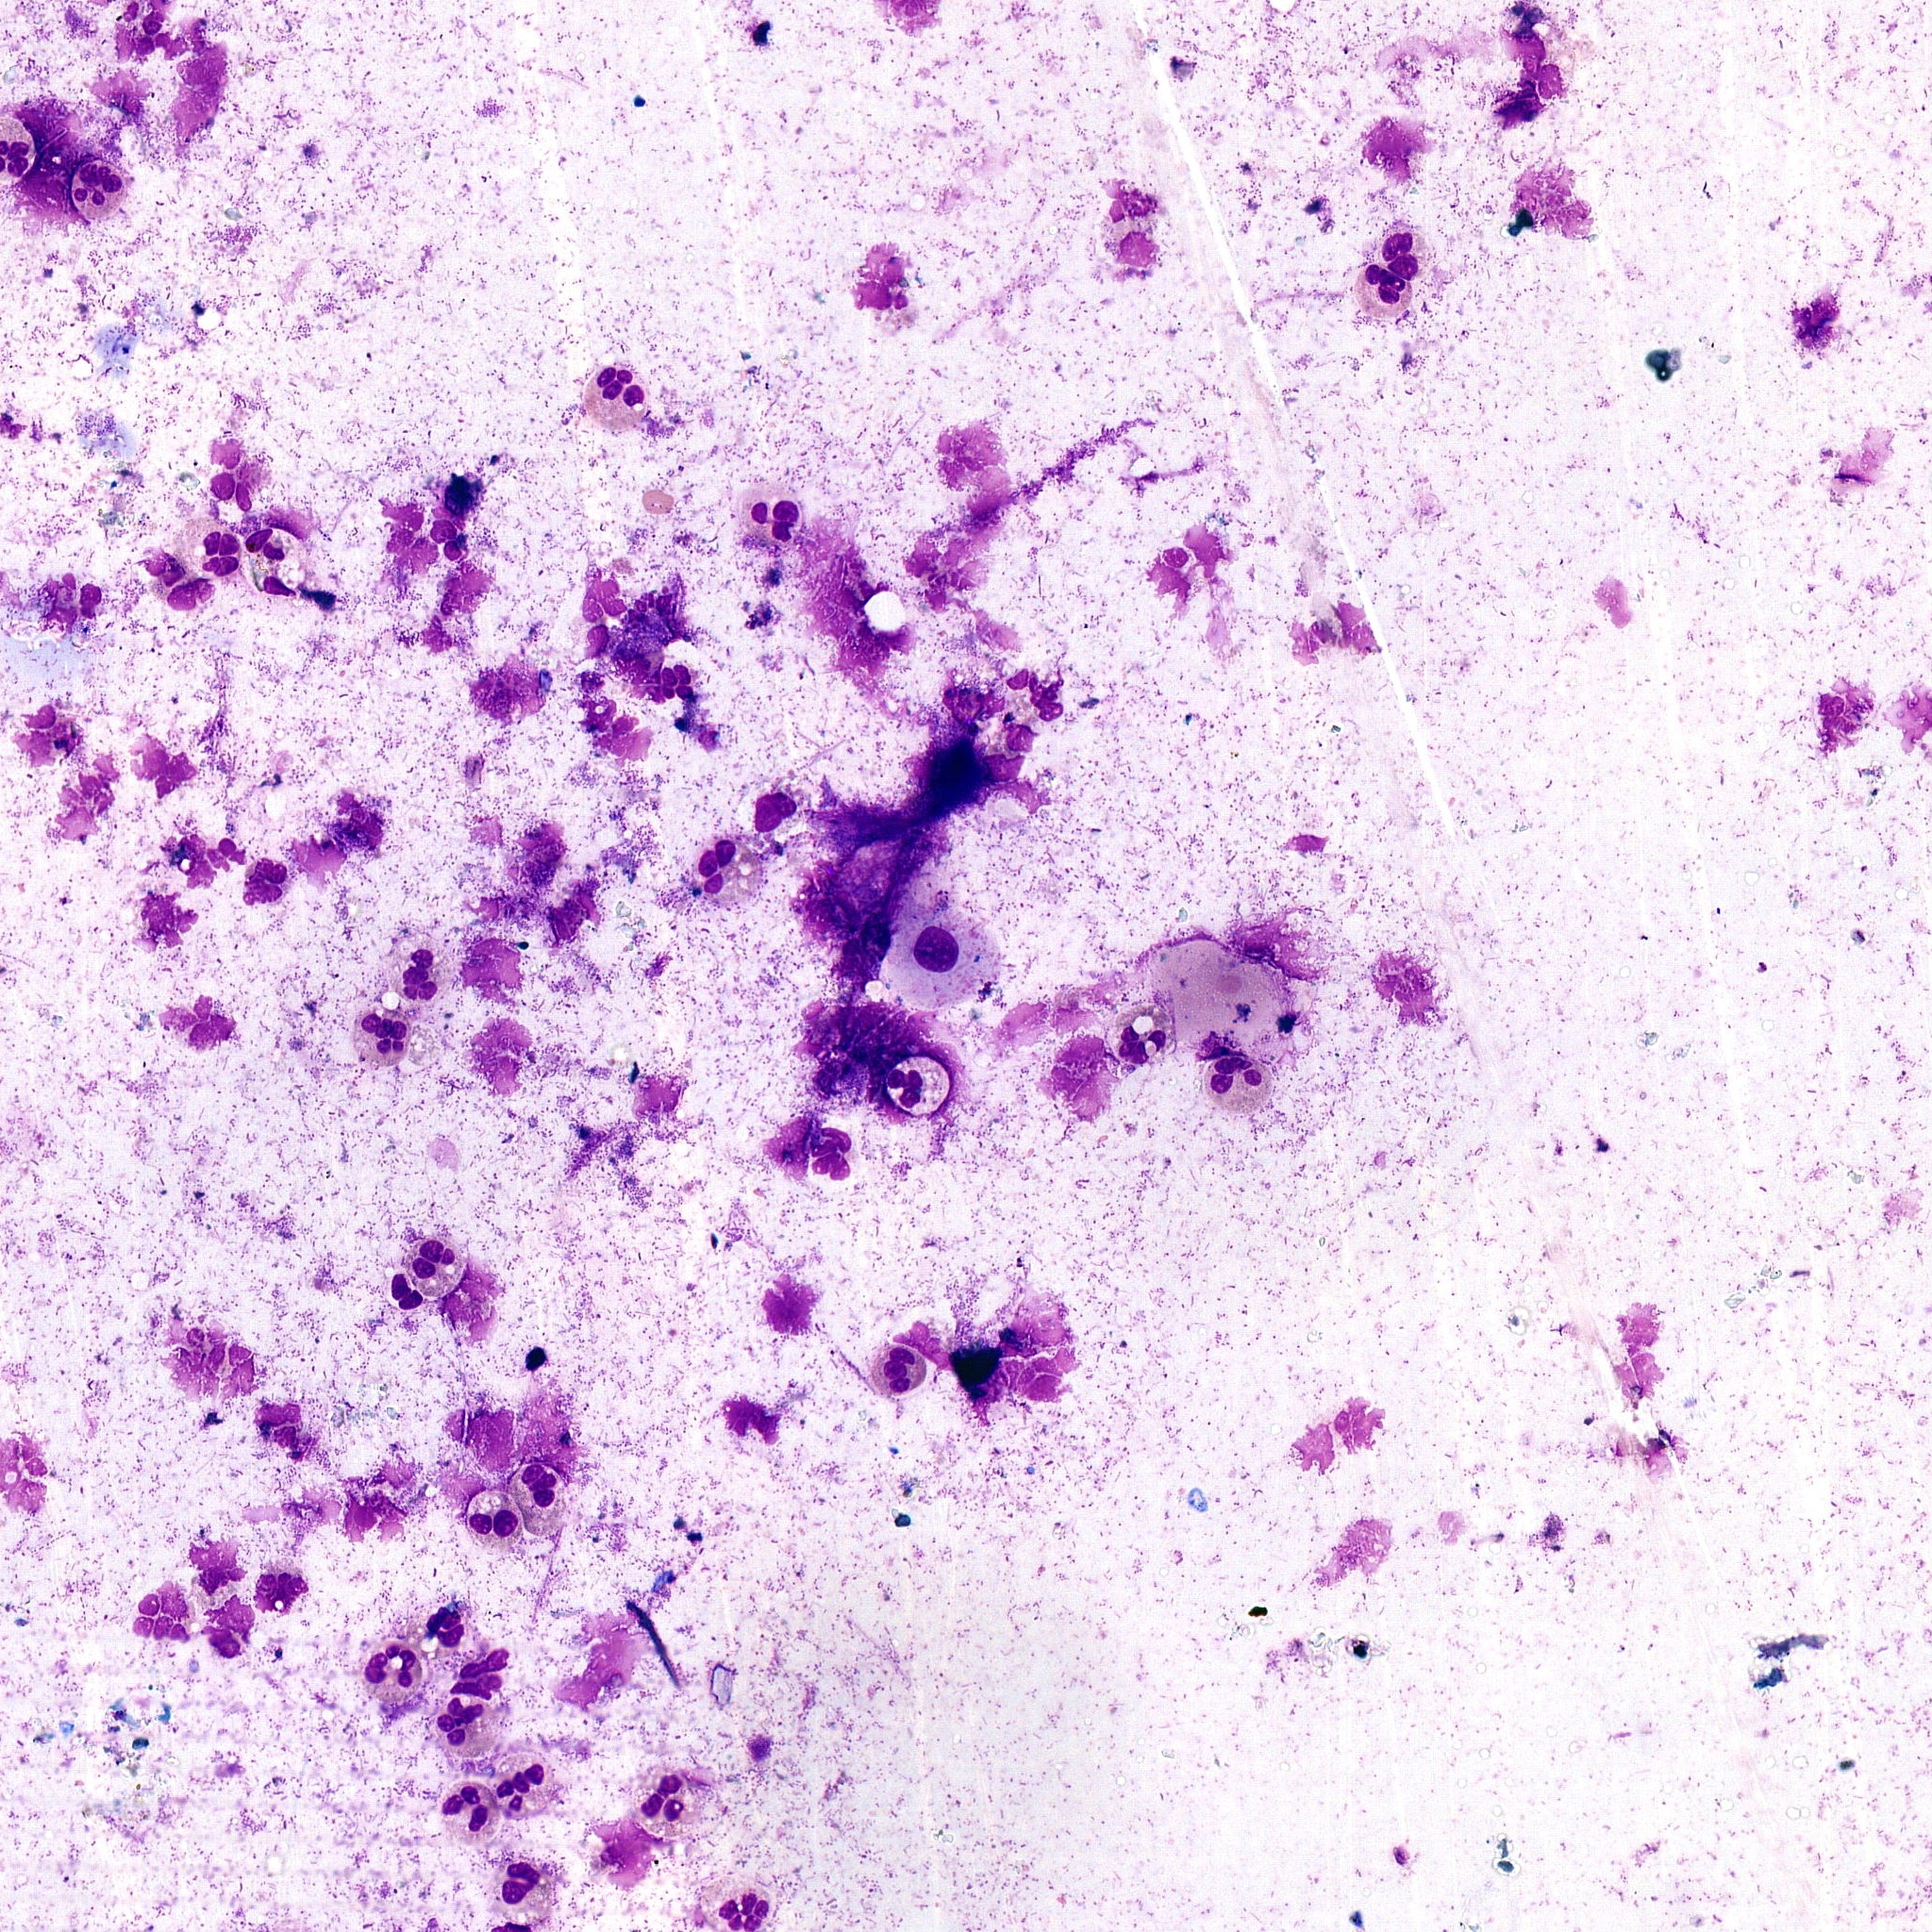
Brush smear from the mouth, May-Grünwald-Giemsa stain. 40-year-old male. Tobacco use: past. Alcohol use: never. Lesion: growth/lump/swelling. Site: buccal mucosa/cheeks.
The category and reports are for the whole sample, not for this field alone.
The sample was graded category I on a scale from I to IV: normal or benign squamous epithelial cells, no cytological atypia.
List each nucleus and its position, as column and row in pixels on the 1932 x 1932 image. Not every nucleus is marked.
1. Nucleus: column 935, row 949
Original report on the patient: Normal.
Later read of this slide: Normal, low cell count.